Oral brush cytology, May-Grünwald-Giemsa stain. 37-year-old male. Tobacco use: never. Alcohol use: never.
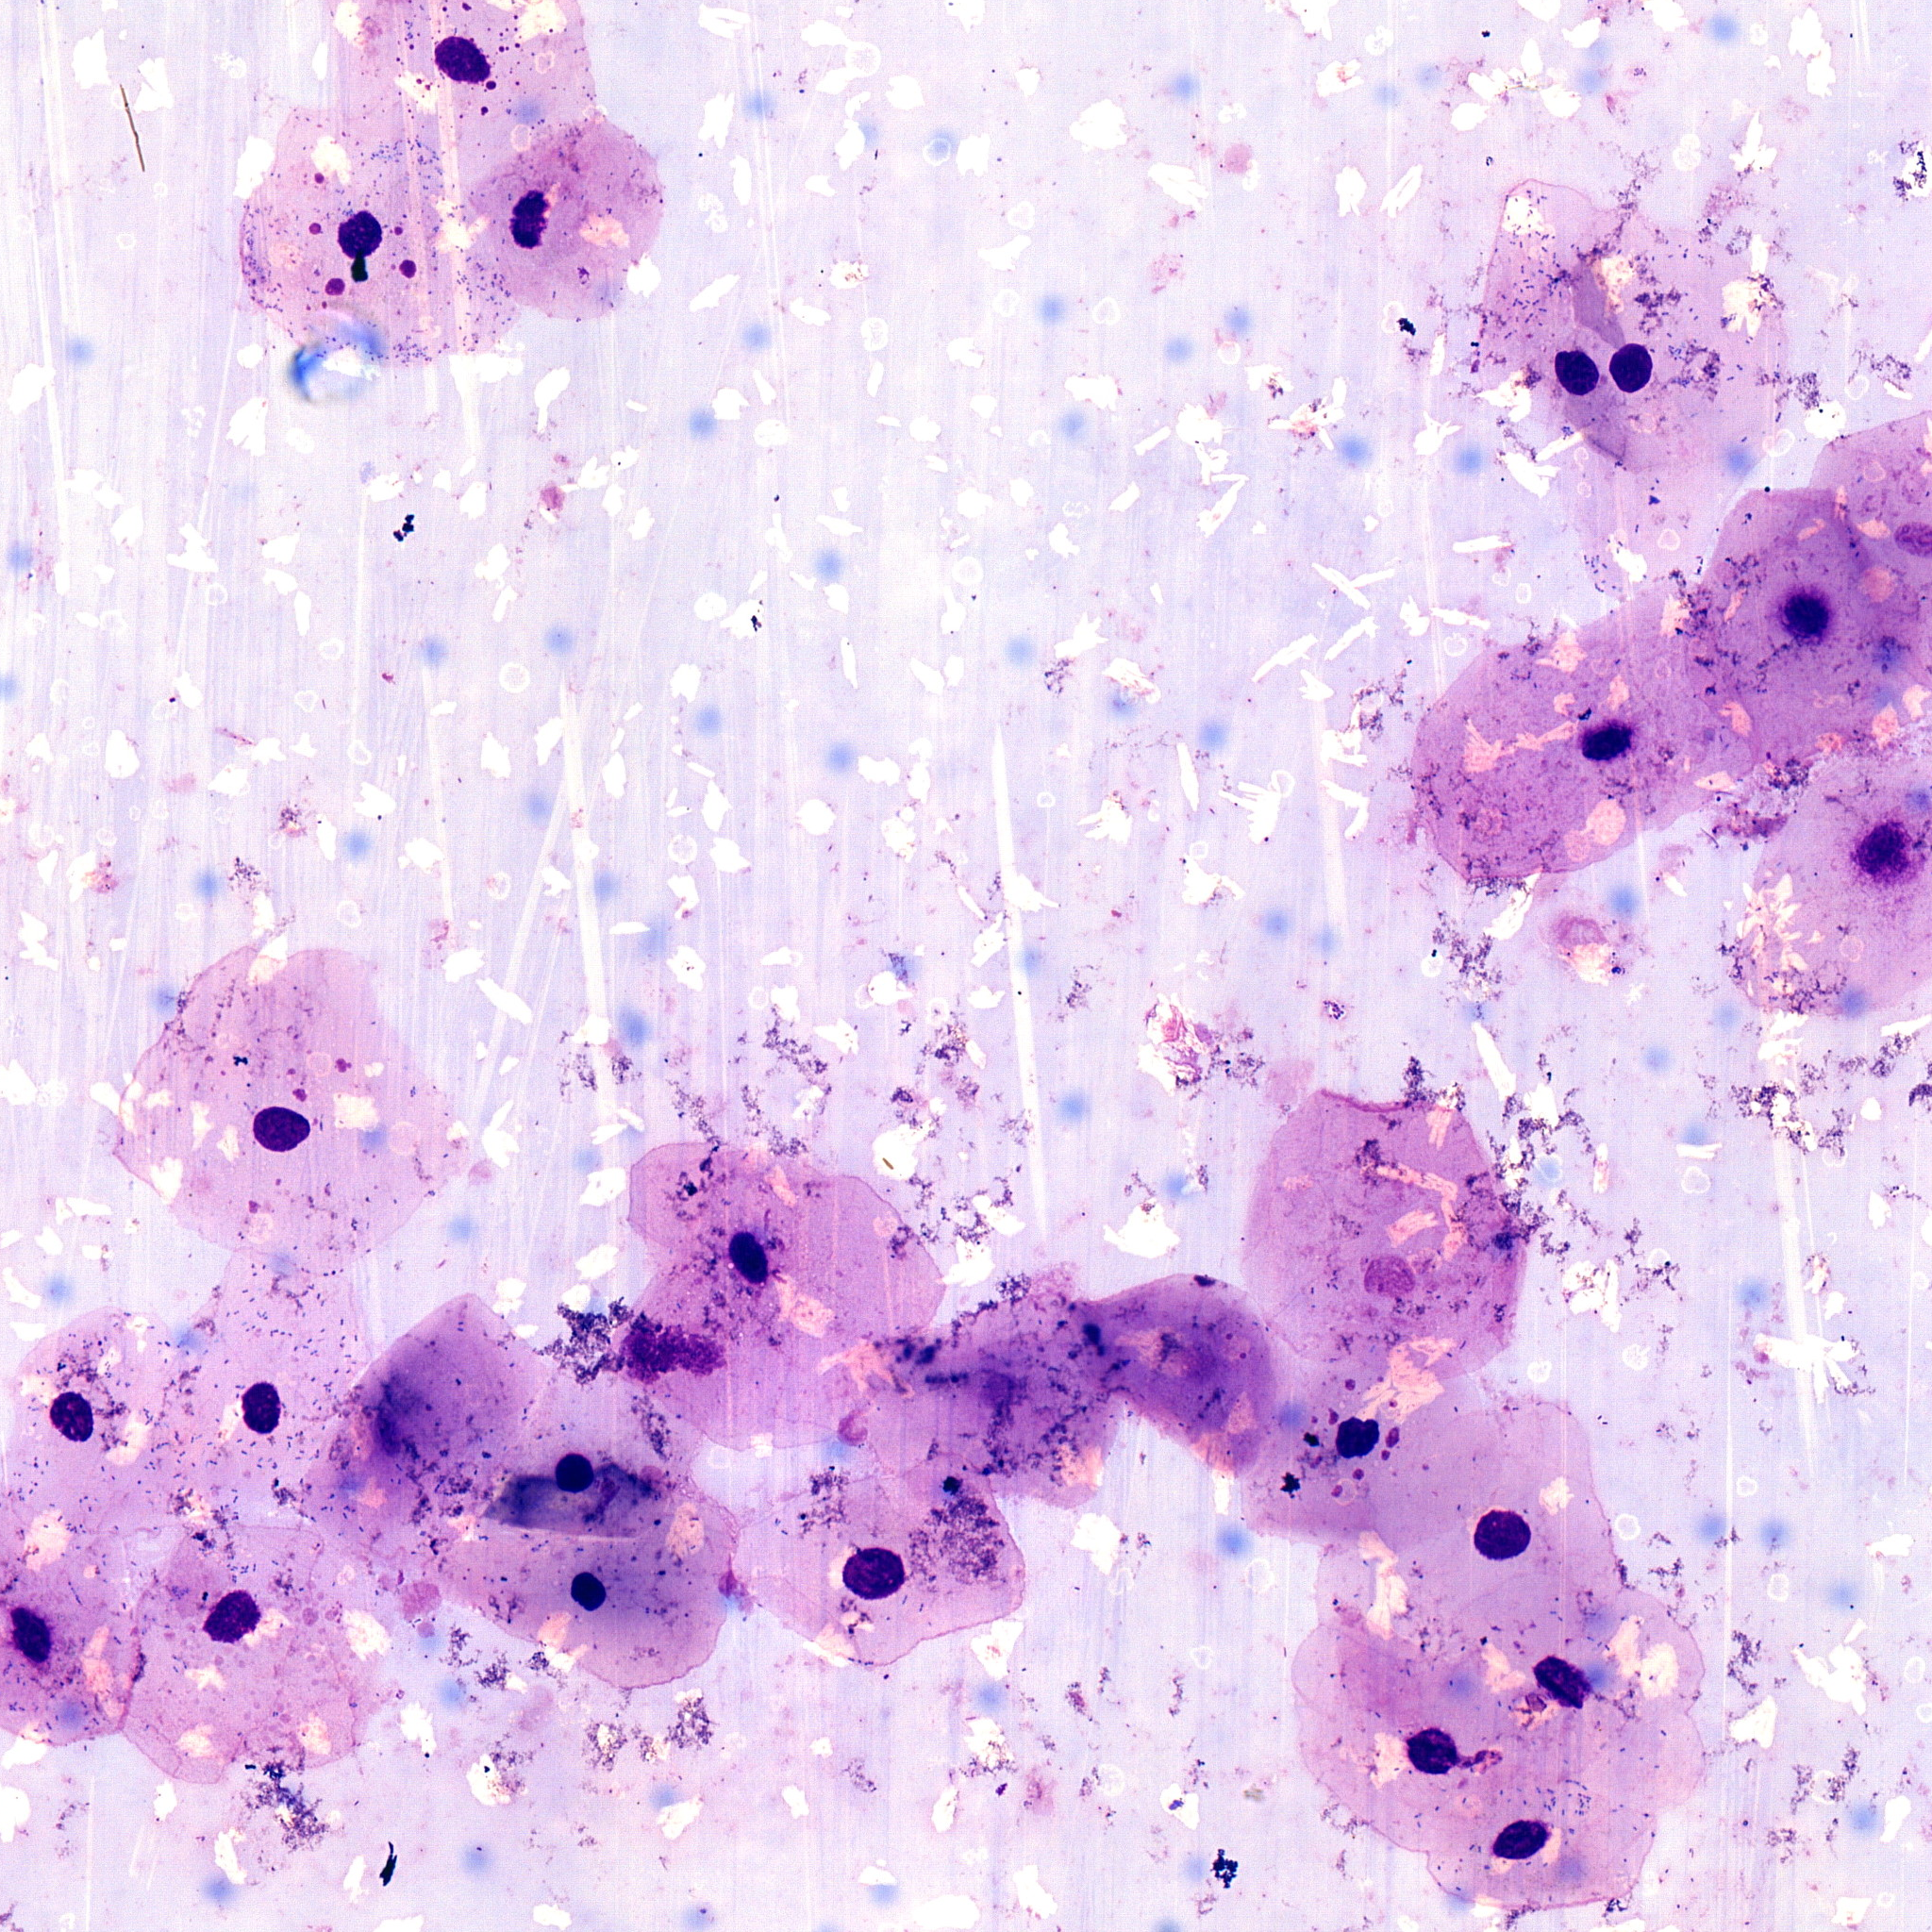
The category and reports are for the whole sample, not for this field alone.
The sample was graded category I on a scale from I to IV: normal or benign squamous epithelial cells, no cytological atypia.
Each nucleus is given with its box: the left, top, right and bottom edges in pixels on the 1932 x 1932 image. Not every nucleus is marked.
Nuclei: left=435, top=37, right=489, bottom=81; left=512, top=191, right=546, bottom=249; left=336, top=210, right=382, bottom=257; left=1609, top=343, right=1653, bottom=392; left=1554, top=350, right=1599, bottom=395; left=1780, top=590, right=1830, bottom=641; left=1578, top=719, right=1634, bottom=762; left=1855, top=822, right=1913, bottom=886; left=252, top=1107, right=310, bottom=1152; left=728, top=1231, right=770, bottom=1285; left=240, top=1381, right=281, bottom=1434; left=50, top=1393, right=95, bottom=1441; left=1335, top=1416, right=1379, bottom=1457; left=554, top=1453, right=594, bottom=1492; left=1472, top=1507, right=1531, bottom=1560; left=841, top=1547, right=907, bottom=1599; left=570, top=1572, right=607, bottom=1611; left=206, top=1591, right=260, bottom=1642; left=9, top=1607, right=52, bottom=1663; left=1533, top=1657, right=1590, bottom=1708; left=1405, top=1727, right=1459, bottom=1774; left=1491, top=1819, right=1553, bottom=1860
First report, for the patient: Superficial squamous epithelial cells in an amorphous background.
Second report, for this slide: NILM.